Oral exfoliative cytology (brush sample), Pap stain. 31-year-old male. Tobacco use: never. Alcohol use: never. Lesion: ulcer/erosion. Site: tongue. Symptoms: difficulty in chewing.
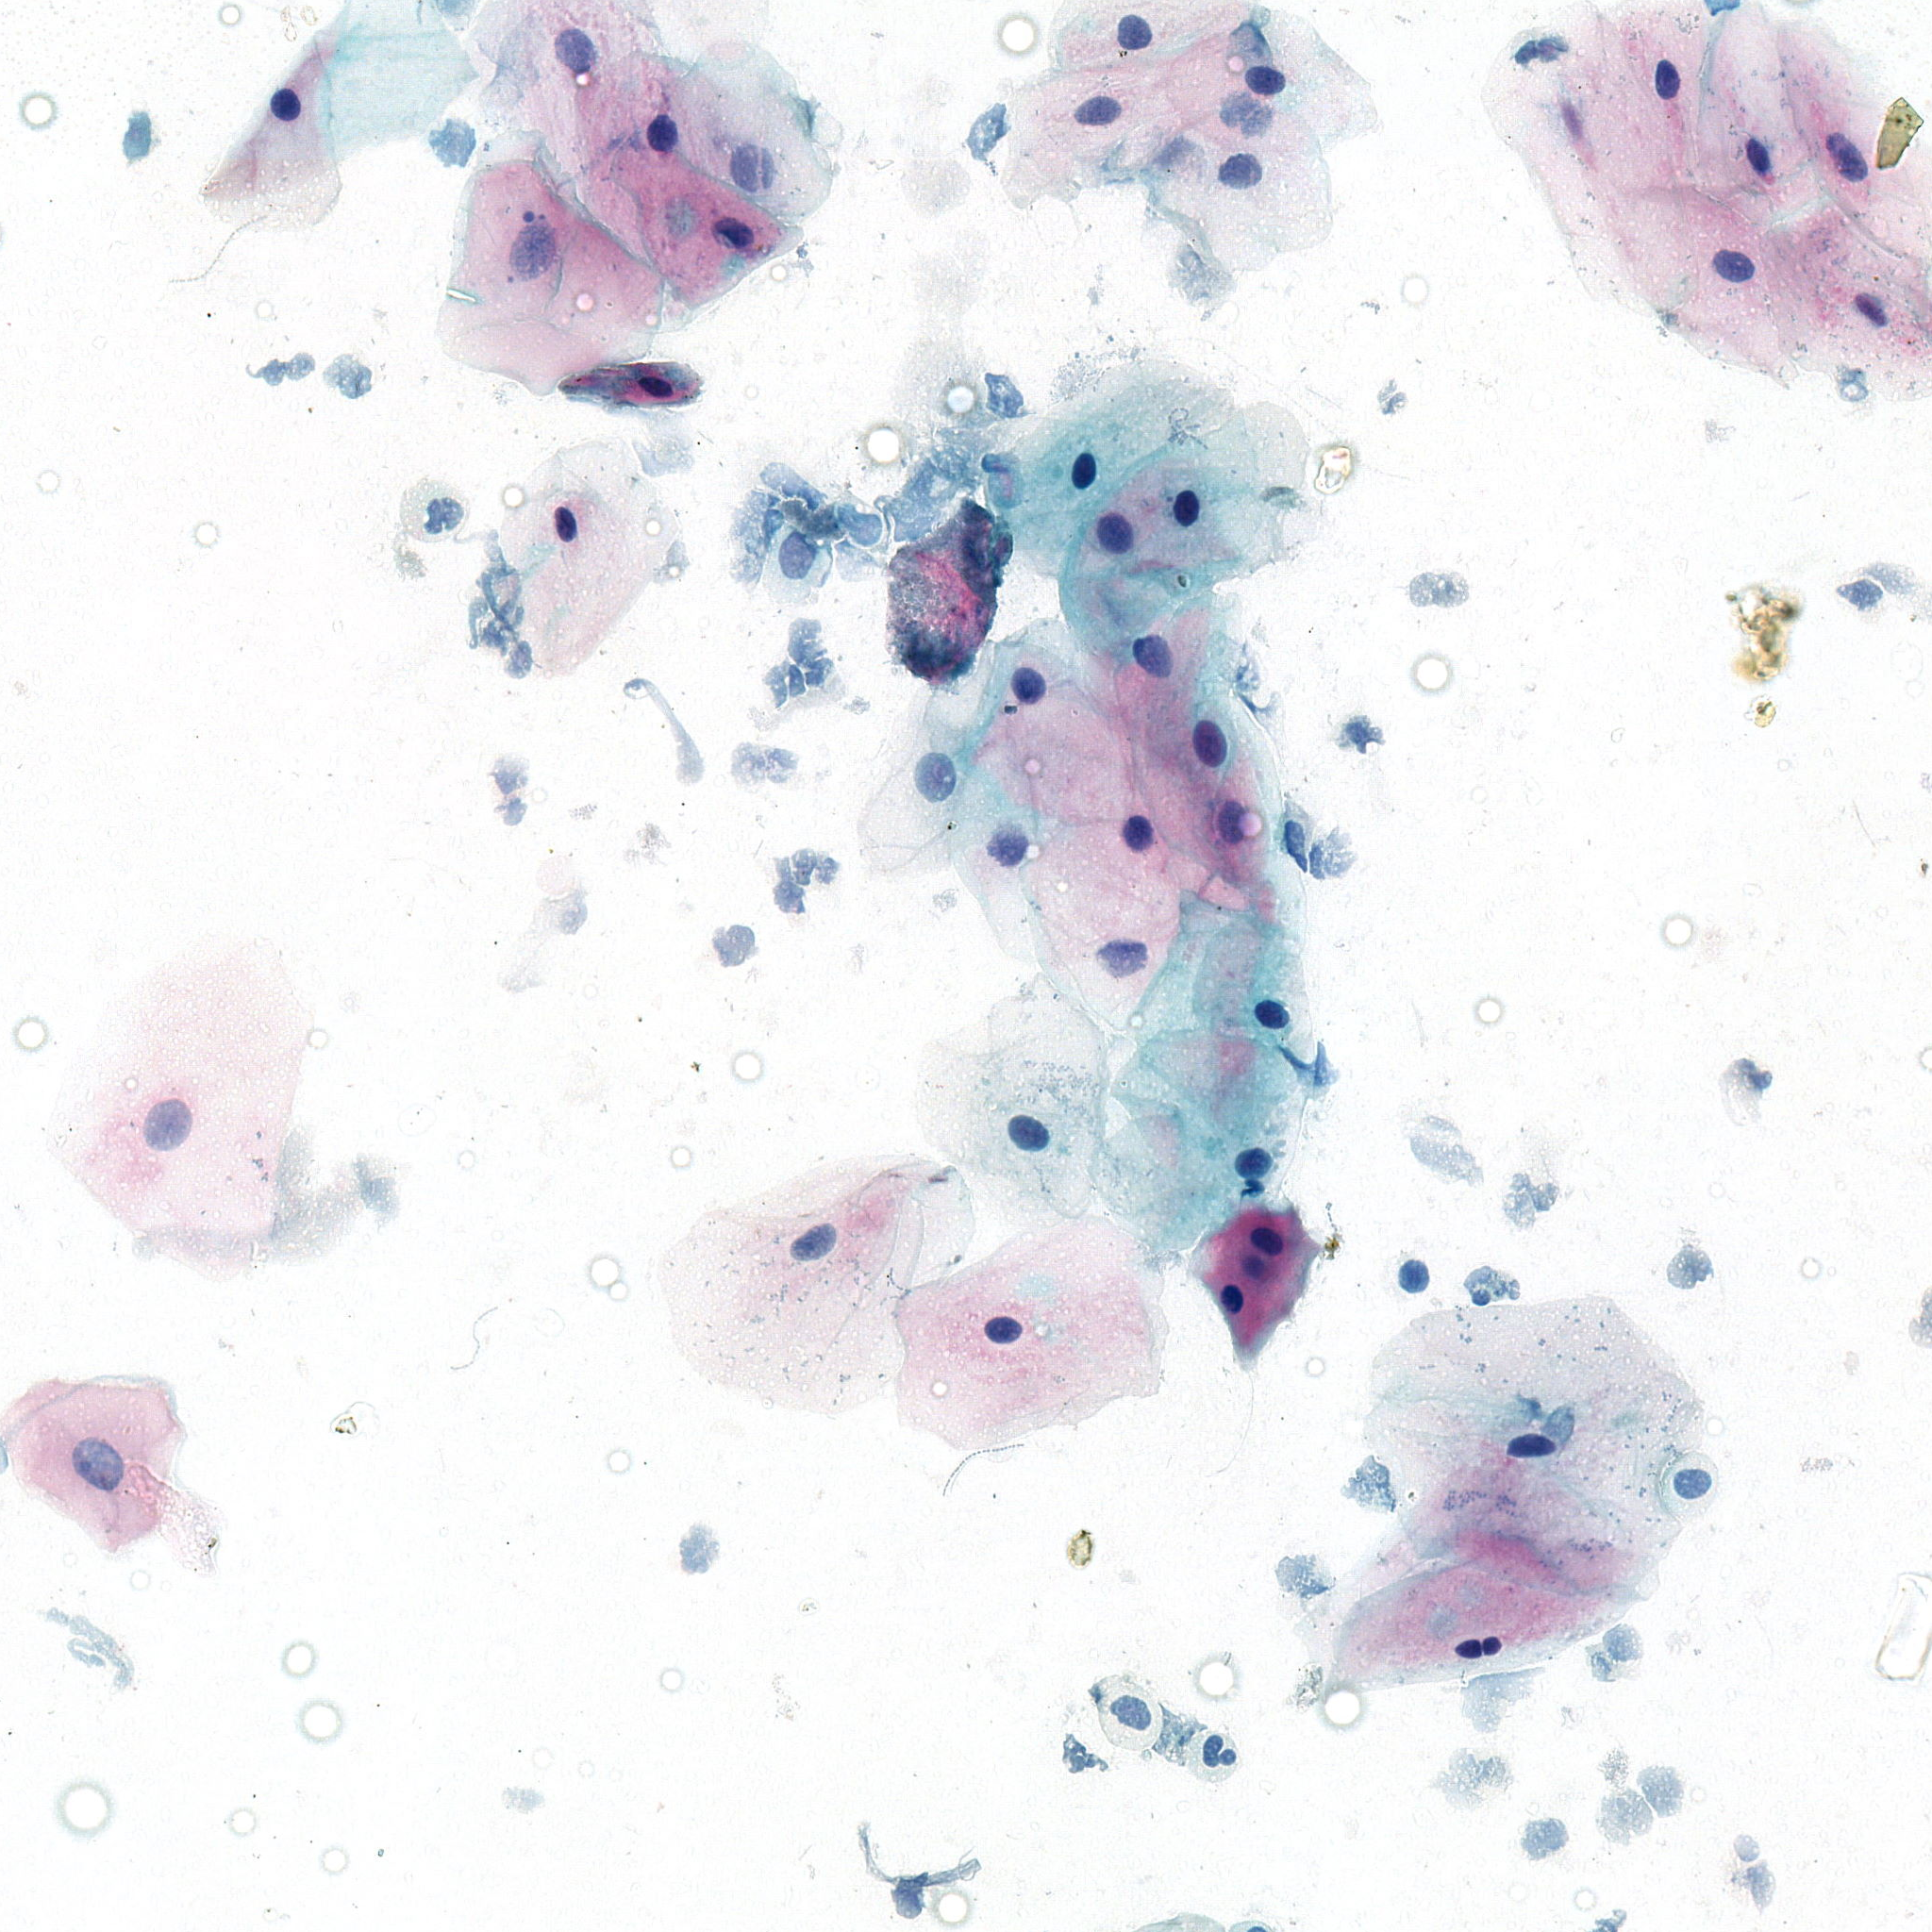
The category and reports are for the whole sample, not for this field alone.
Cytological category of the sample: II or III of IV, mild changes up to atypical or suspicious cells, not definitely malignant.
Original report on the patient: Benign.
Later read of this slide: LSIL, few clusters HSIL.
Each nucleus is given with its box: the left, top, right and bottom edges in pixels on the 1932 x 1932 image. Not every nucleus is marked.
Nuclei: left=1117, top=14, right=1152, bottom=49; left=554, top=29, right=594, bottom=71; left=1655, top=59, right=1679, bottom=98; left=1244, top=66, right=1285, bottom=94; left=270, top=88, right=300, bottom=121; left=1074, top=95, right=1121, bottom=125; left=646, top=114, right=677, bottom=152; left=1745, top=138, right=1771, bottom=175; left=1825, top=132, right=1867, bottom=181; left=1218, top=153, right=1261, bottom=189; left=713, top=218, right=754, bottom=247; left=508, top=222, right=555, bottom=280; left=1712, top=249, right=1755, bottom=282; left=1854, top=292, right=1888, bottom=326; left=637, top=375, right=672, bottom=397; left=1072, top=452, right=1096, bottom=489; left=1173, top=490, right=1199, bottom=525; left=554, top=507, right=576, bottom=541; left=1096, top=512, right=1133, bottom=553; left=1133, top=635, right=1172, bottom=676; left=1010, top=667, right=1045, bottom=703; left=1192, top=720, right=1226, bottom=766; left=915, top=753, right=954, bottom=802; left=1216, top=800, right=1245, bottom=842; left=1122, top=815, right=1154, bottom=851; left=987, top=825, right=1028, bottom=866; left=1097, top=940, right=1147, bottom=979; left=1254, top=1000, right=1289, bottom=1028; left=143, top=1099, right=192, bottom=1150; left=1008, top=1115, right=1049, bottom=1151; left=1234, top=1148, right=1270, bottom=1179; left=1251, top=1228, right=1281, bottom=1254; left=791, top=1223, right=836, bottom=1260; left=1241, top=1256, right=1264, bottom=1277; left=1222, top=1284, right=1242, bottom=1313; left=984, top=1316, right=1022, bottom=1343; left=1507, top=1433, right=1556, bottom=1457; left=72, top=1438, right=124, bottom=1491; left=1483, top=1637, right=1501, bottom=1656; left=1456, top=1639, right=1480, bottom=1658